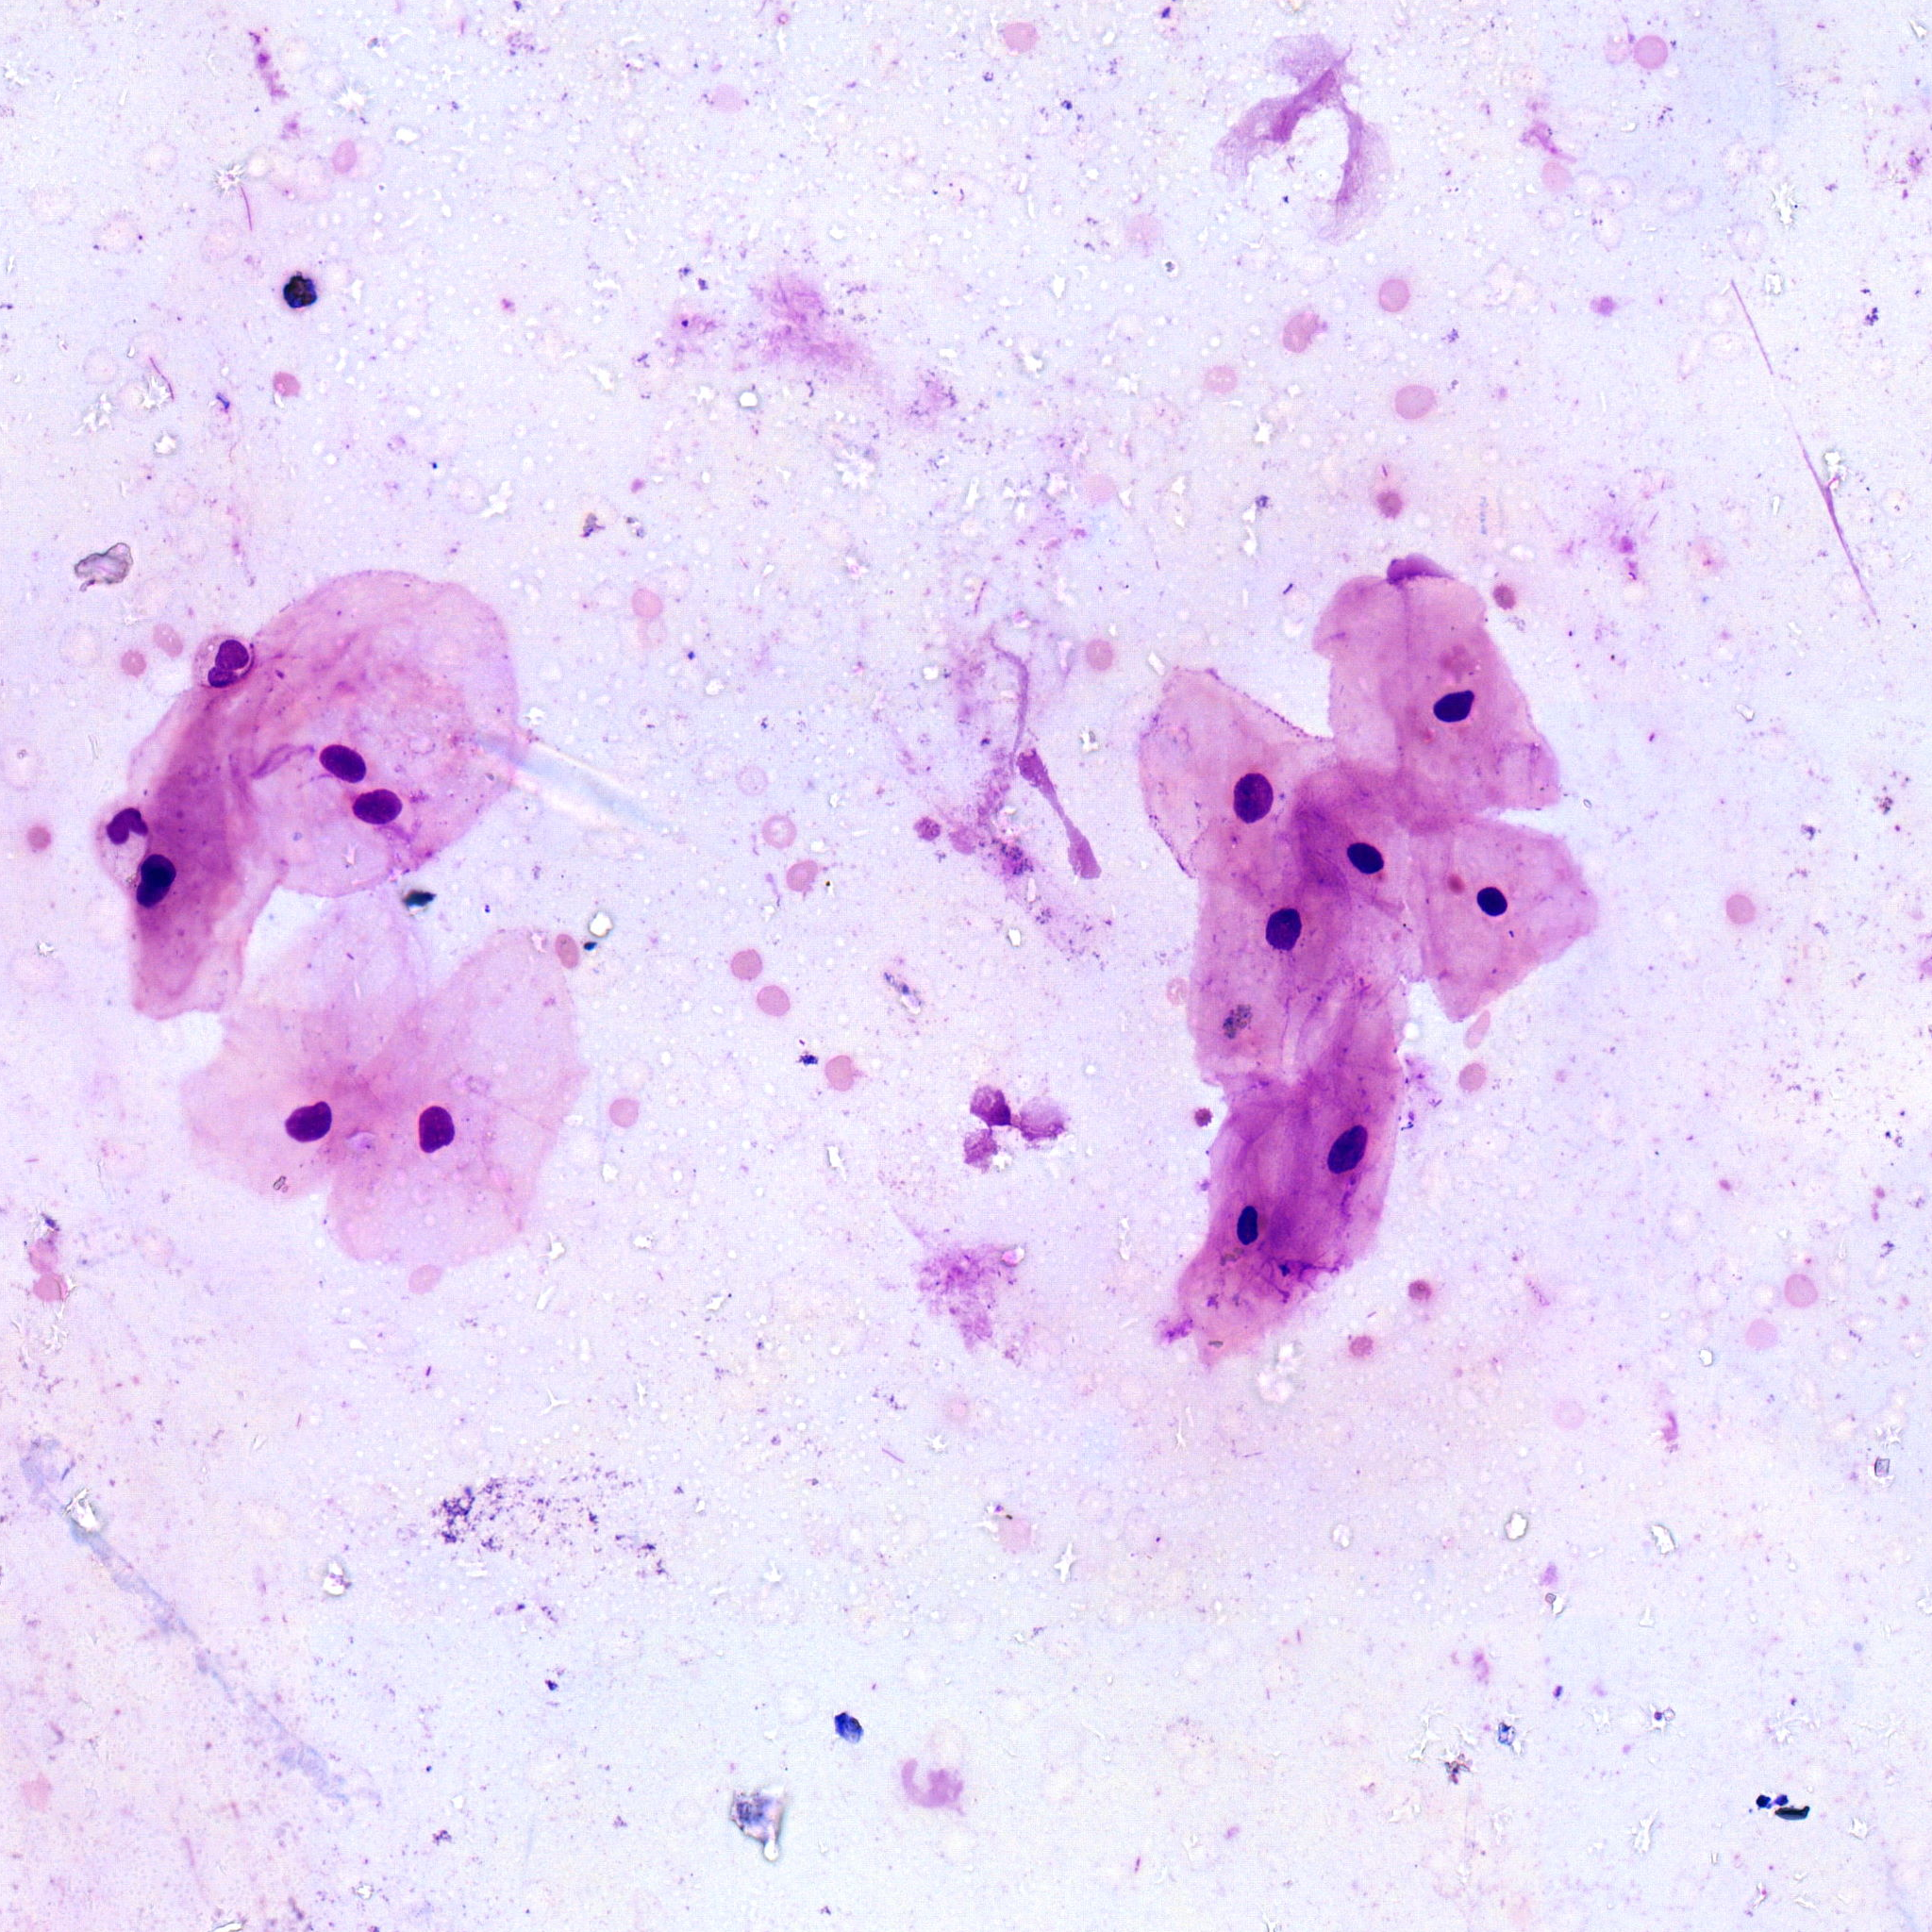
Oral exfoliative cytology (brush sample), May-Grünwald-Giemsa stain.
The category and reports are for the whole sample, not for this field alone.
Cytological category of the sample: I of IV, normal or benign squamous epithelial cells, no cytological atypia.
Original report on the patient: Normal.
Later read of this slide: NILM.
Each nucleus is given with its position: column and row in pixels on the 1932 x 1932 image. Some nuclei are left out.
Nuclei: column 232, row 654; column 223, row 676; column 1453, row 706; column 342, row 763; column 1252, row 797; column 376, row 806; column 134, row 822; column 118, row 829; column 1365, row 858; column 158, row 871; column 153, row 895; column 1491, row 901; column 1282, row 928; column 308, row 1121; column 436, row 1129; column 1347, row 1150; column 1247, row 1225